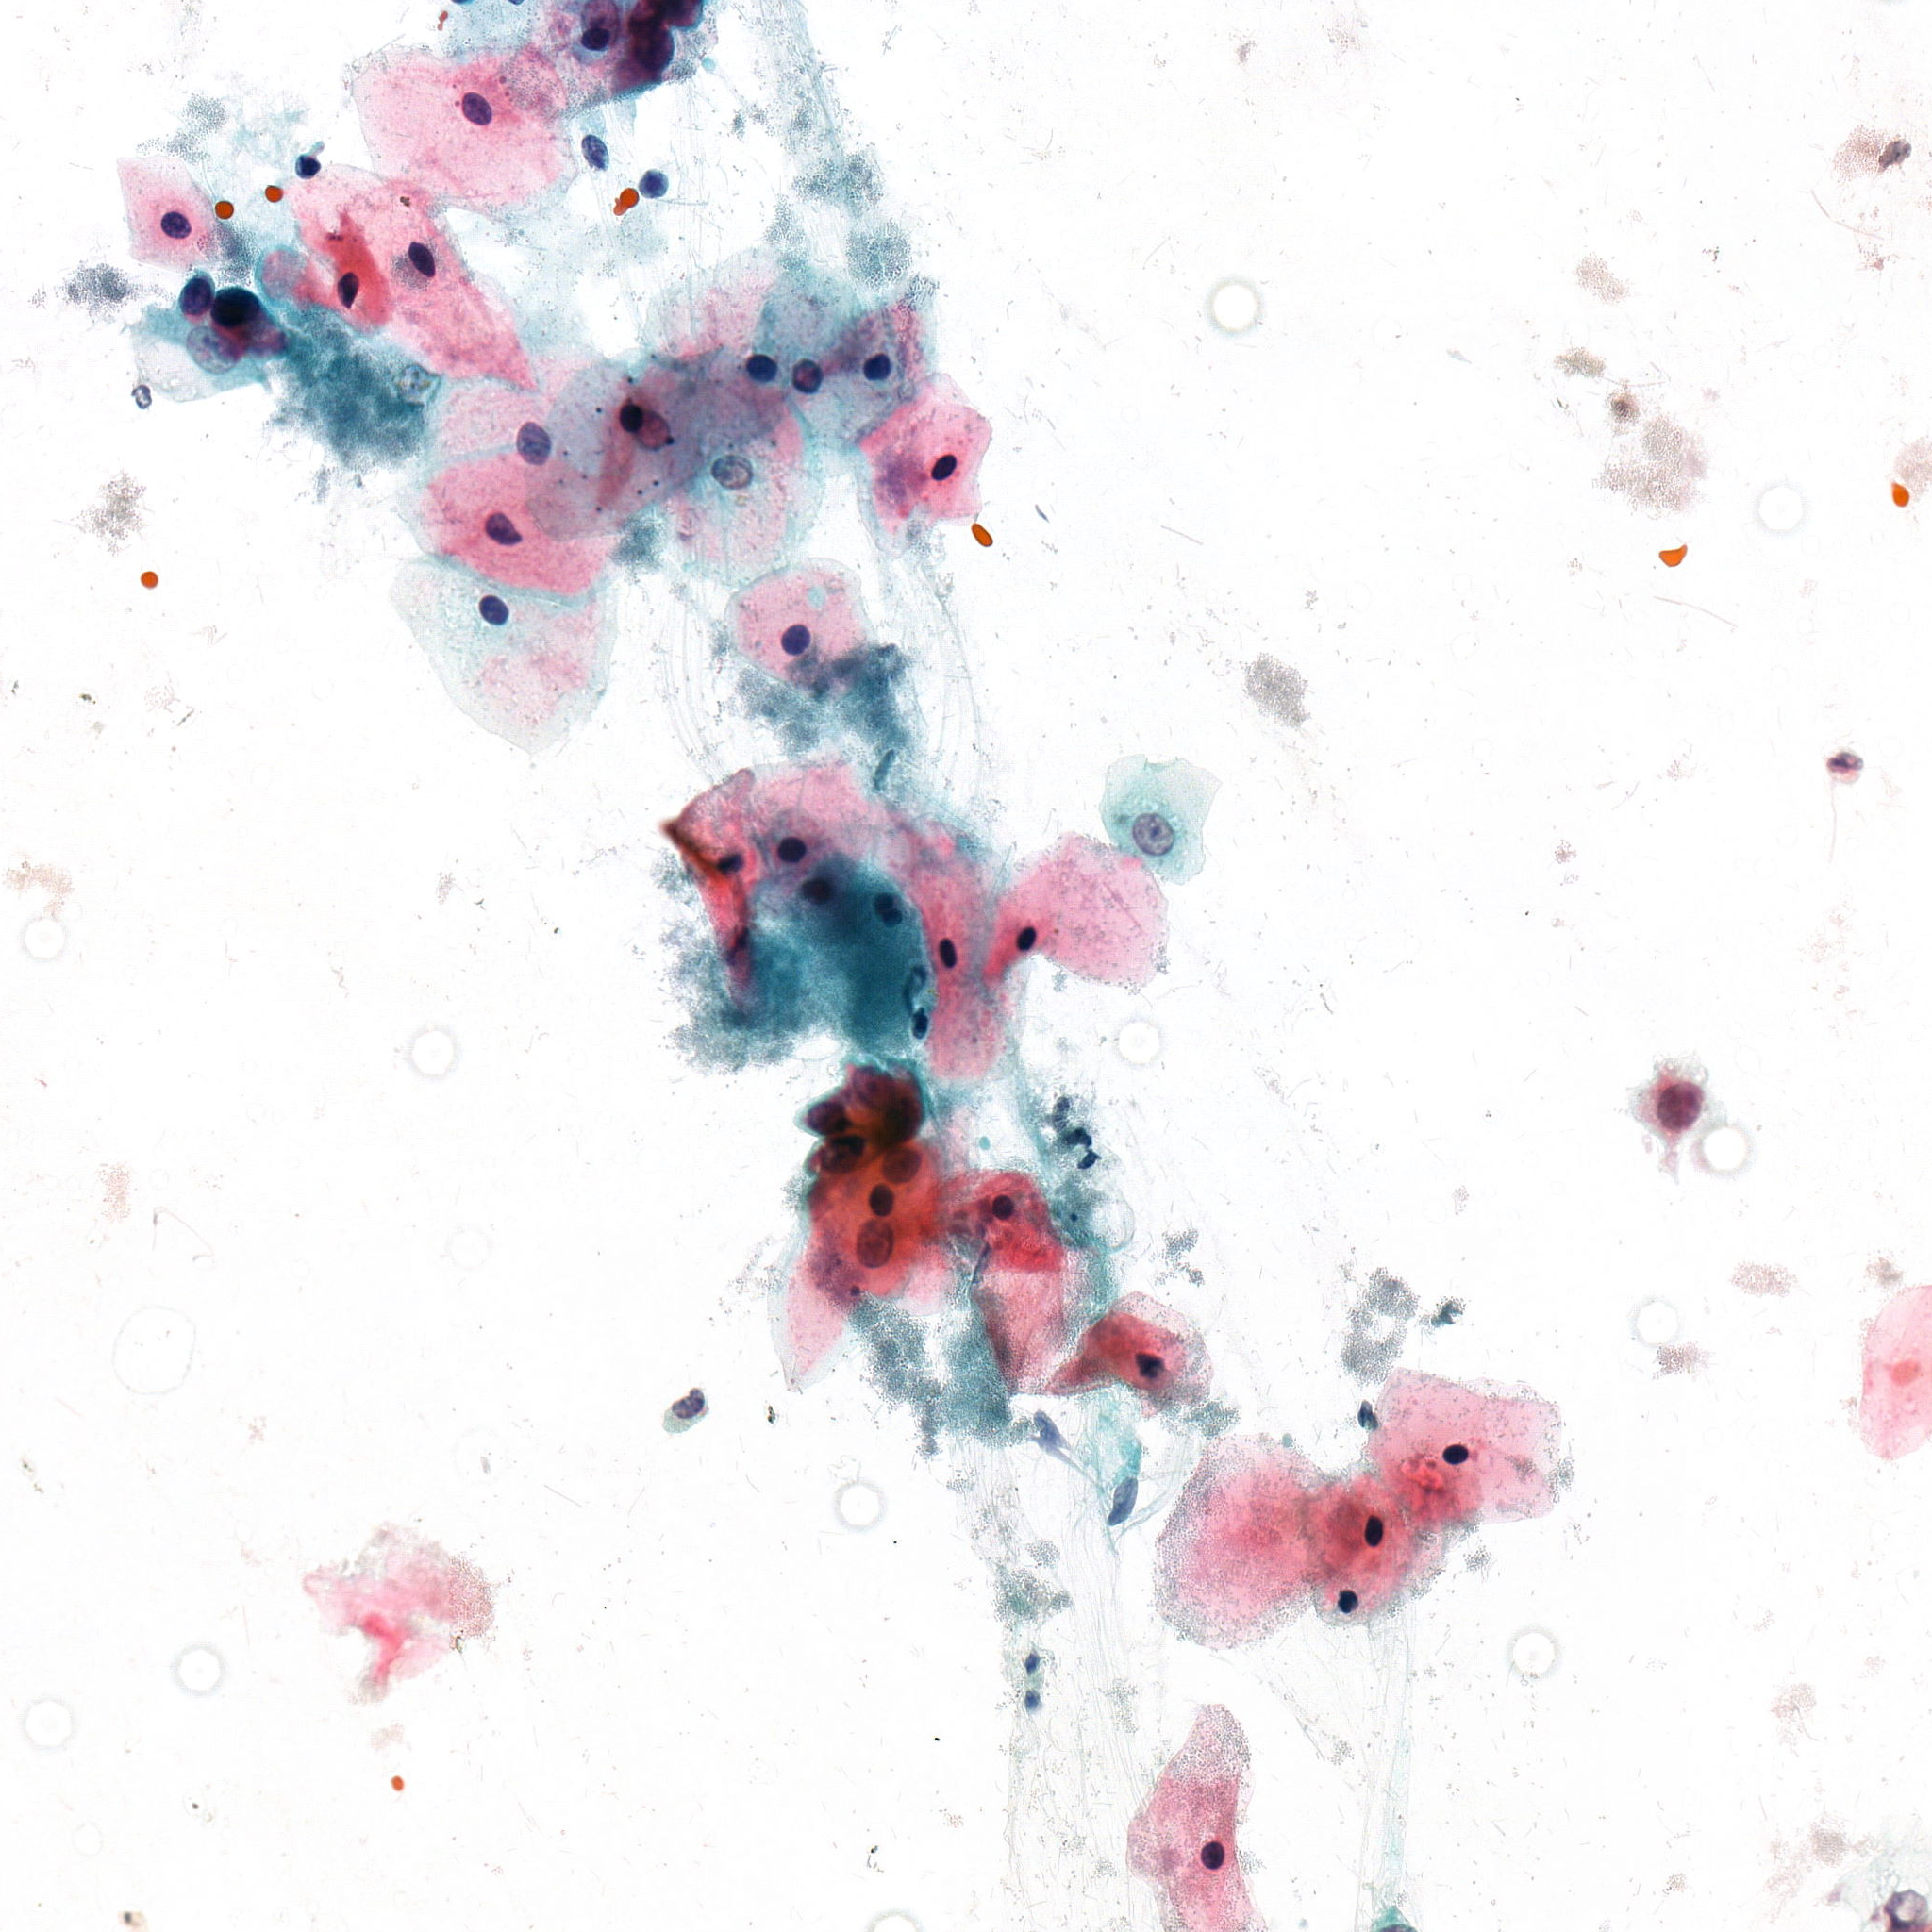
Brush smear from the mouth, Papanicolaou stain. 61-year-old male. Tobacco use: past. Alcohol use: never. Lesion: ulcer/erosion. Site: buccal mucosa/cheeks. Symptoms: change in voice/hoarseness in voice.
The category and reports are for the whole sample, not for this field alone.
Cytological category of the sample: II or III of IV, changes from mild to suspicious, short of a definite malignant diagnosis.
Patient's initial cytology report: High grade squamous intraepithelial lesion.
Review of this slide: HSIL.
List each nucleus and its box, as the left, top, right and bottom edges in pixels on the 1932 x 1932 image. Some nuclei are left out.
Nuclei: left=582, top=27, right=610, bottom=52; left=460, top=92, right=492, bottom=126; left=160, top=211, right=191, bottom=239; left=408, top=241, right=438, bottom=277; left=337, top=272, right=360, bottom=308; left=181, top=278, right=212, bottom=314; left=212, top=288, right=260, bottom=326; left=862, top=354, right=891, bottom=381; left=746, top=356, right=776, bottom=384; left=791, top=358, right=823, bottom=395; left=637, top=410, right=670, bottom=449; left=516, top=422, right=551, bottom=467; left=930, top=454, right=958, bottom=481; left=714, top=456, right=754, bottom=490; left=486, top=512, right=524, bottom=545; left=478, top=595, right=510, bottom=627; left=781, top=623, right=812, bottom=655; left=778, top=836, right=807, bottom=863; left=718, top=853, right=743, bottom=875; left=802, top=878, right=833, bottom=907; left=1017, top=924, right=1036, bottom=951; left=938, top=938, right=957, bottom=969; left=854, top=1066, right=896, bottom=1110; left=809, top=1104, right=847, bottom=1131; left=887, top=1098, right=920, bottom=1143; left=824, top=1136, right=862, bottom=1170; left=883, top=1149, right=922, bottom=1184; left=871, top=1185, right=893, bottom=1215; left=993, top=1195, right=1014, bottom=1218; left=858, top=1221, right=894, bottom=1270; left=1135, top=1353, right=1164, bottom=1380; left=1443, top=1445, right=1470, bottom=1466; left=1365, top=1515, right=1383, bottom=1547; left=1338, top=1590, right=1358, bottom=1614; left=1200, top=1841, right=1224, bottom=1870